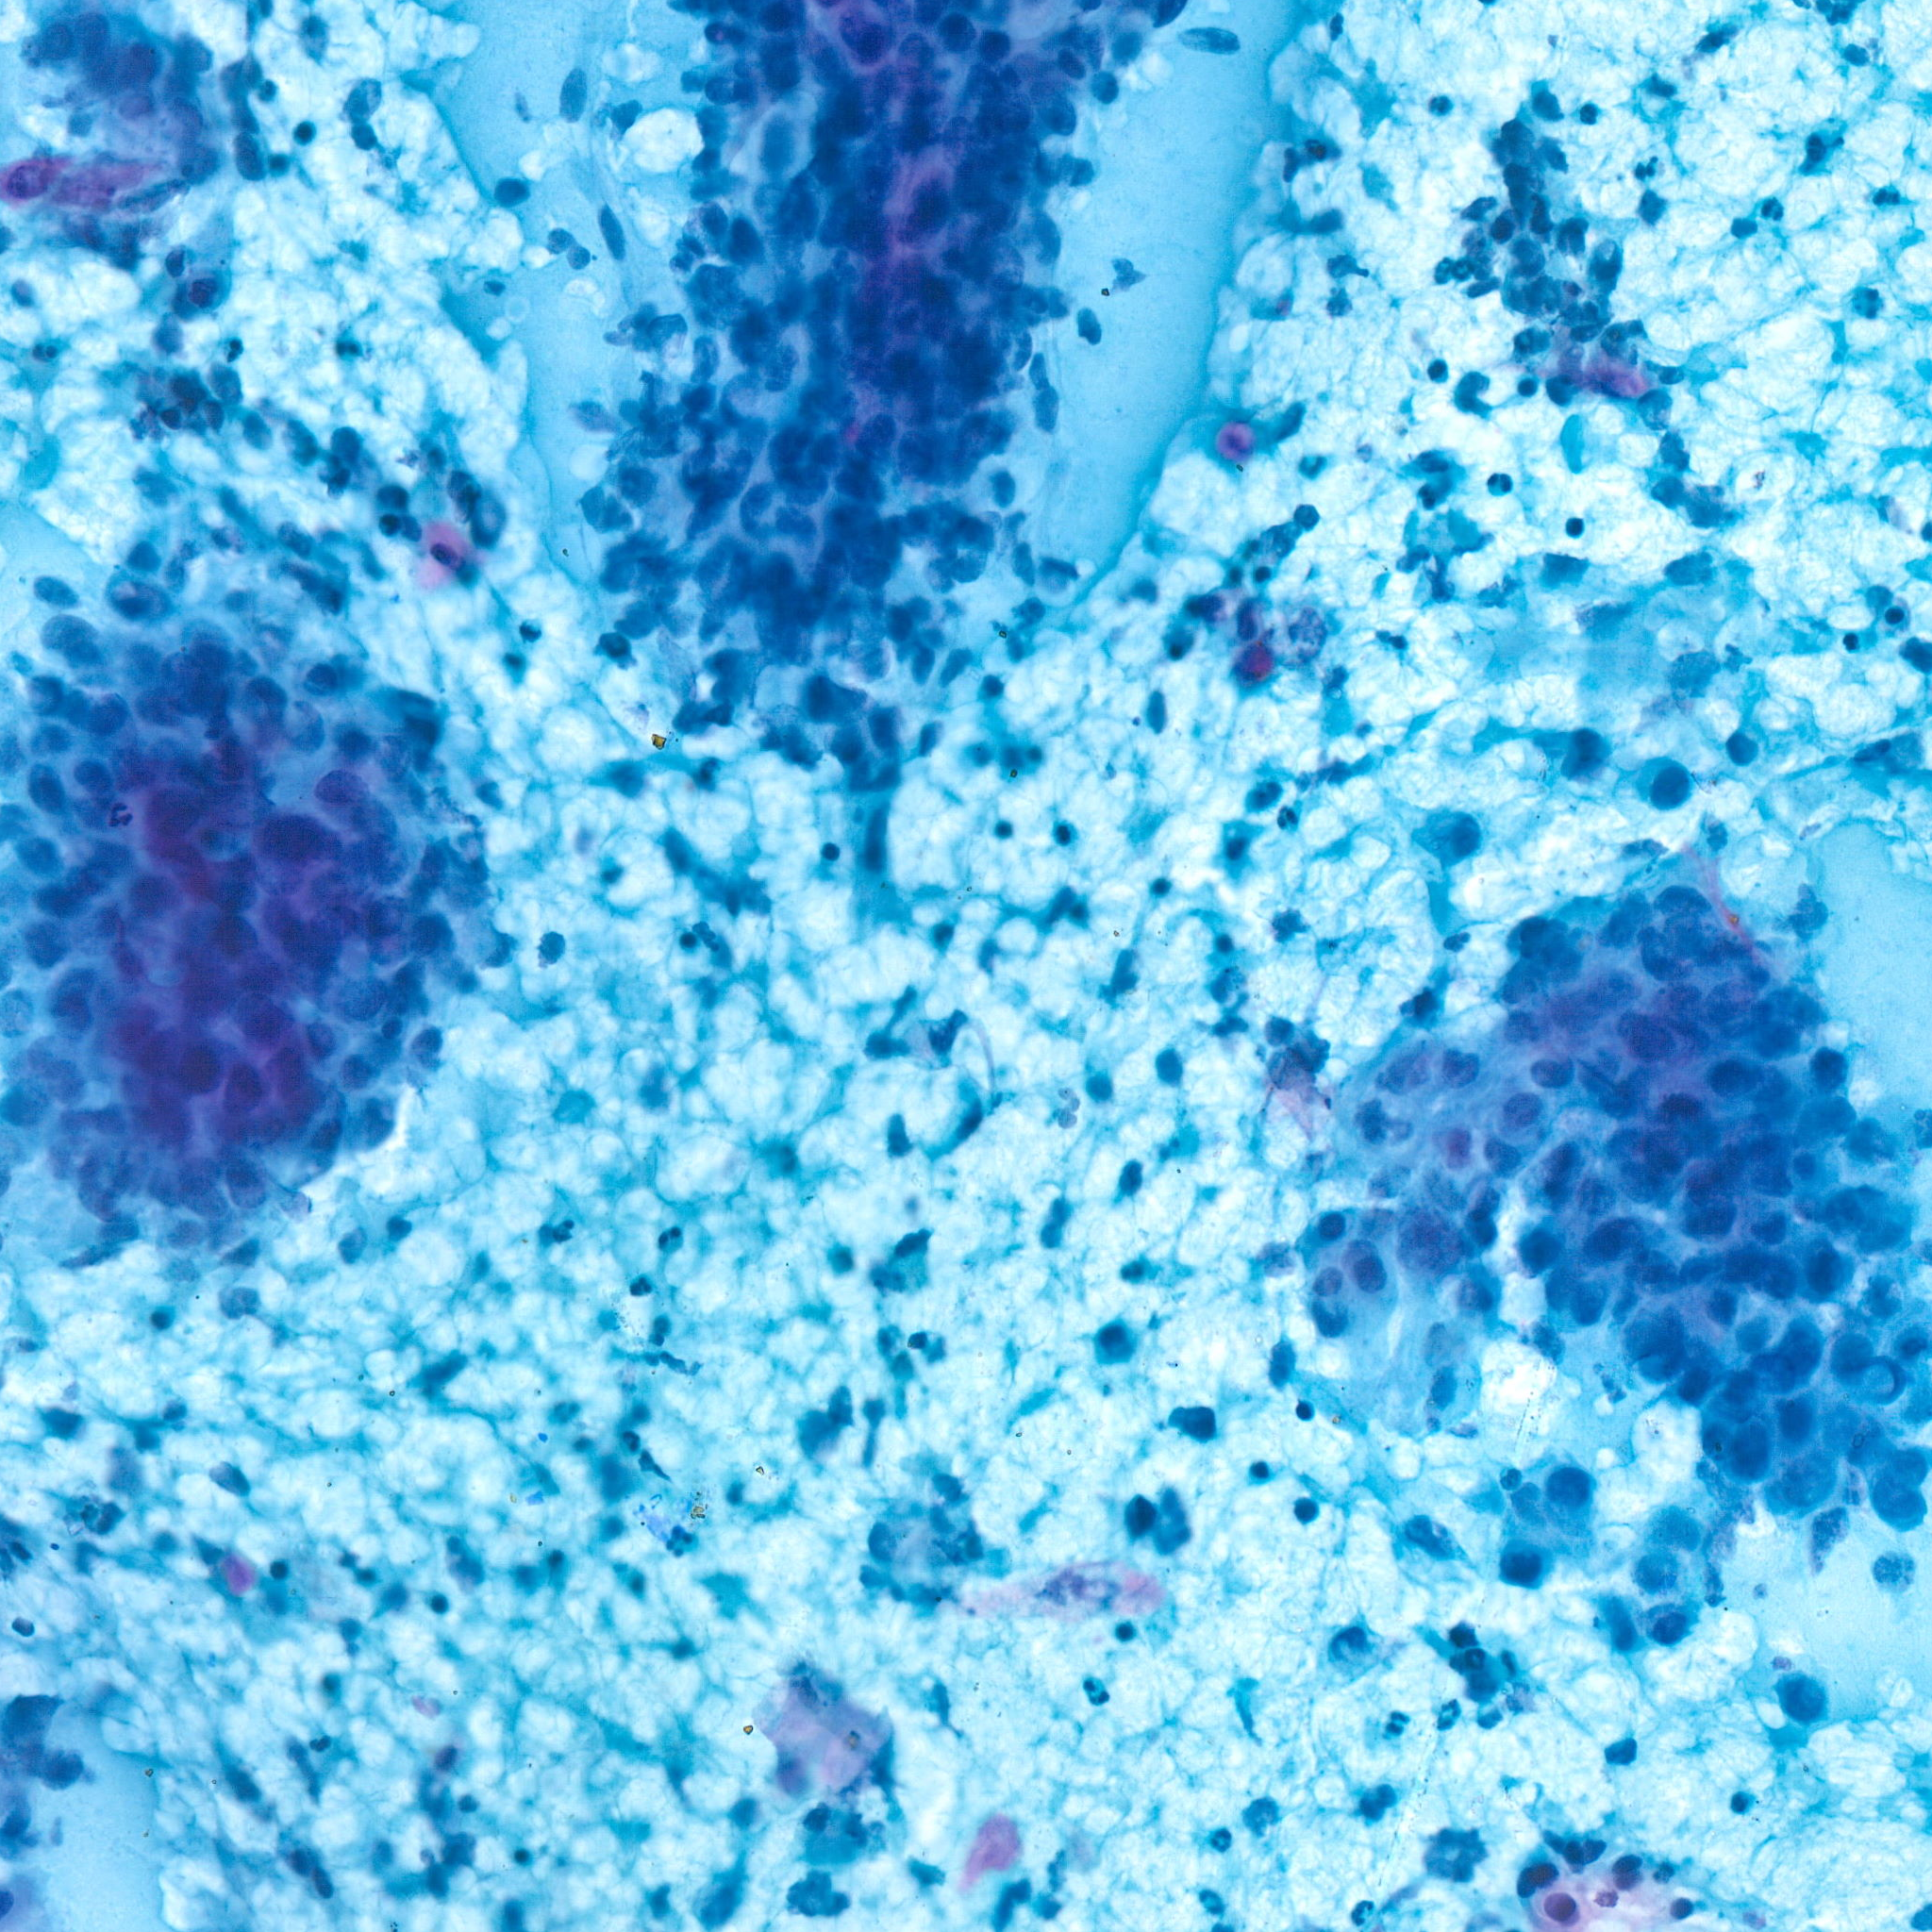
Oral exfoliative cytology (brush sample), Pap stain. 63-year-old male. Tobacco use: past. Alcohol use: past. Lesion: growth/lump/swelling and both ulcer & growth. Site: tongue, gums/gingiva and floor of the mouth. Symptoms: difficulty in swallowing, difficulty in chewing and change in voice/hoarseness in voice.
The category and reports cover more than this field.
The sample was graded category IV on a scale from I to IV: malignant cells.
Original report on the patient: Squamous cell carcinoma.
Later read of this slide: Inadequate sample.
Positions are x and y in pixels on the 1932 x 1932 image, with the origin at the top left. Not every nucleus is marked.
Nuclei: x=865, y=33; x=958, y=34; x=994, y=46; x=778, y=65; x=1104, y=88; x=727, y=90; x=1053, y=109; x=923, y=214; x=837, y=221; x=748, y=245; x=984, y=436; x=875, y=437; x=917, y=459; x=797, y=467; x=851, y=533; x=184, y=683; x=158, y=708; x=108, y=715; x=95, y=778; x=45, y=787; x=341, y=787; x=175, y=813; x=300, y=840; x=380, y=862; x=232, y=879; x=157, y=896; x=388, y=915; x=336, y=924; x=236, y=937; x=1663, y=955; x=267, y=973; x=215, y=997; x=264, y=1022; x=1648, y=1036; x=201, y=1070; x=1828, y=1072; x=1552, y=1072; x=1737, y=1080; x=242, y=1089; x=1524, y=1112; x=1827, y=1121; x=1774, y=1177; x=1562, y=1177; x=1482, y=1218; x=1709, y=1222; x=1768, y=1230; x=1615, y=1243; x=1540, y=1252; x=1826, y=1266; x=1758, y=1274; x=1560, y=1289; x=1589, y=1302; x=1721, y=1315; x=1663, y=1346; x=1801, y=1350; x=1852, y=1360; x=1773, y=1376; x=1696, y=1386; x=1796, y=1421; x=1750, y=1450; x=1569, y=1487